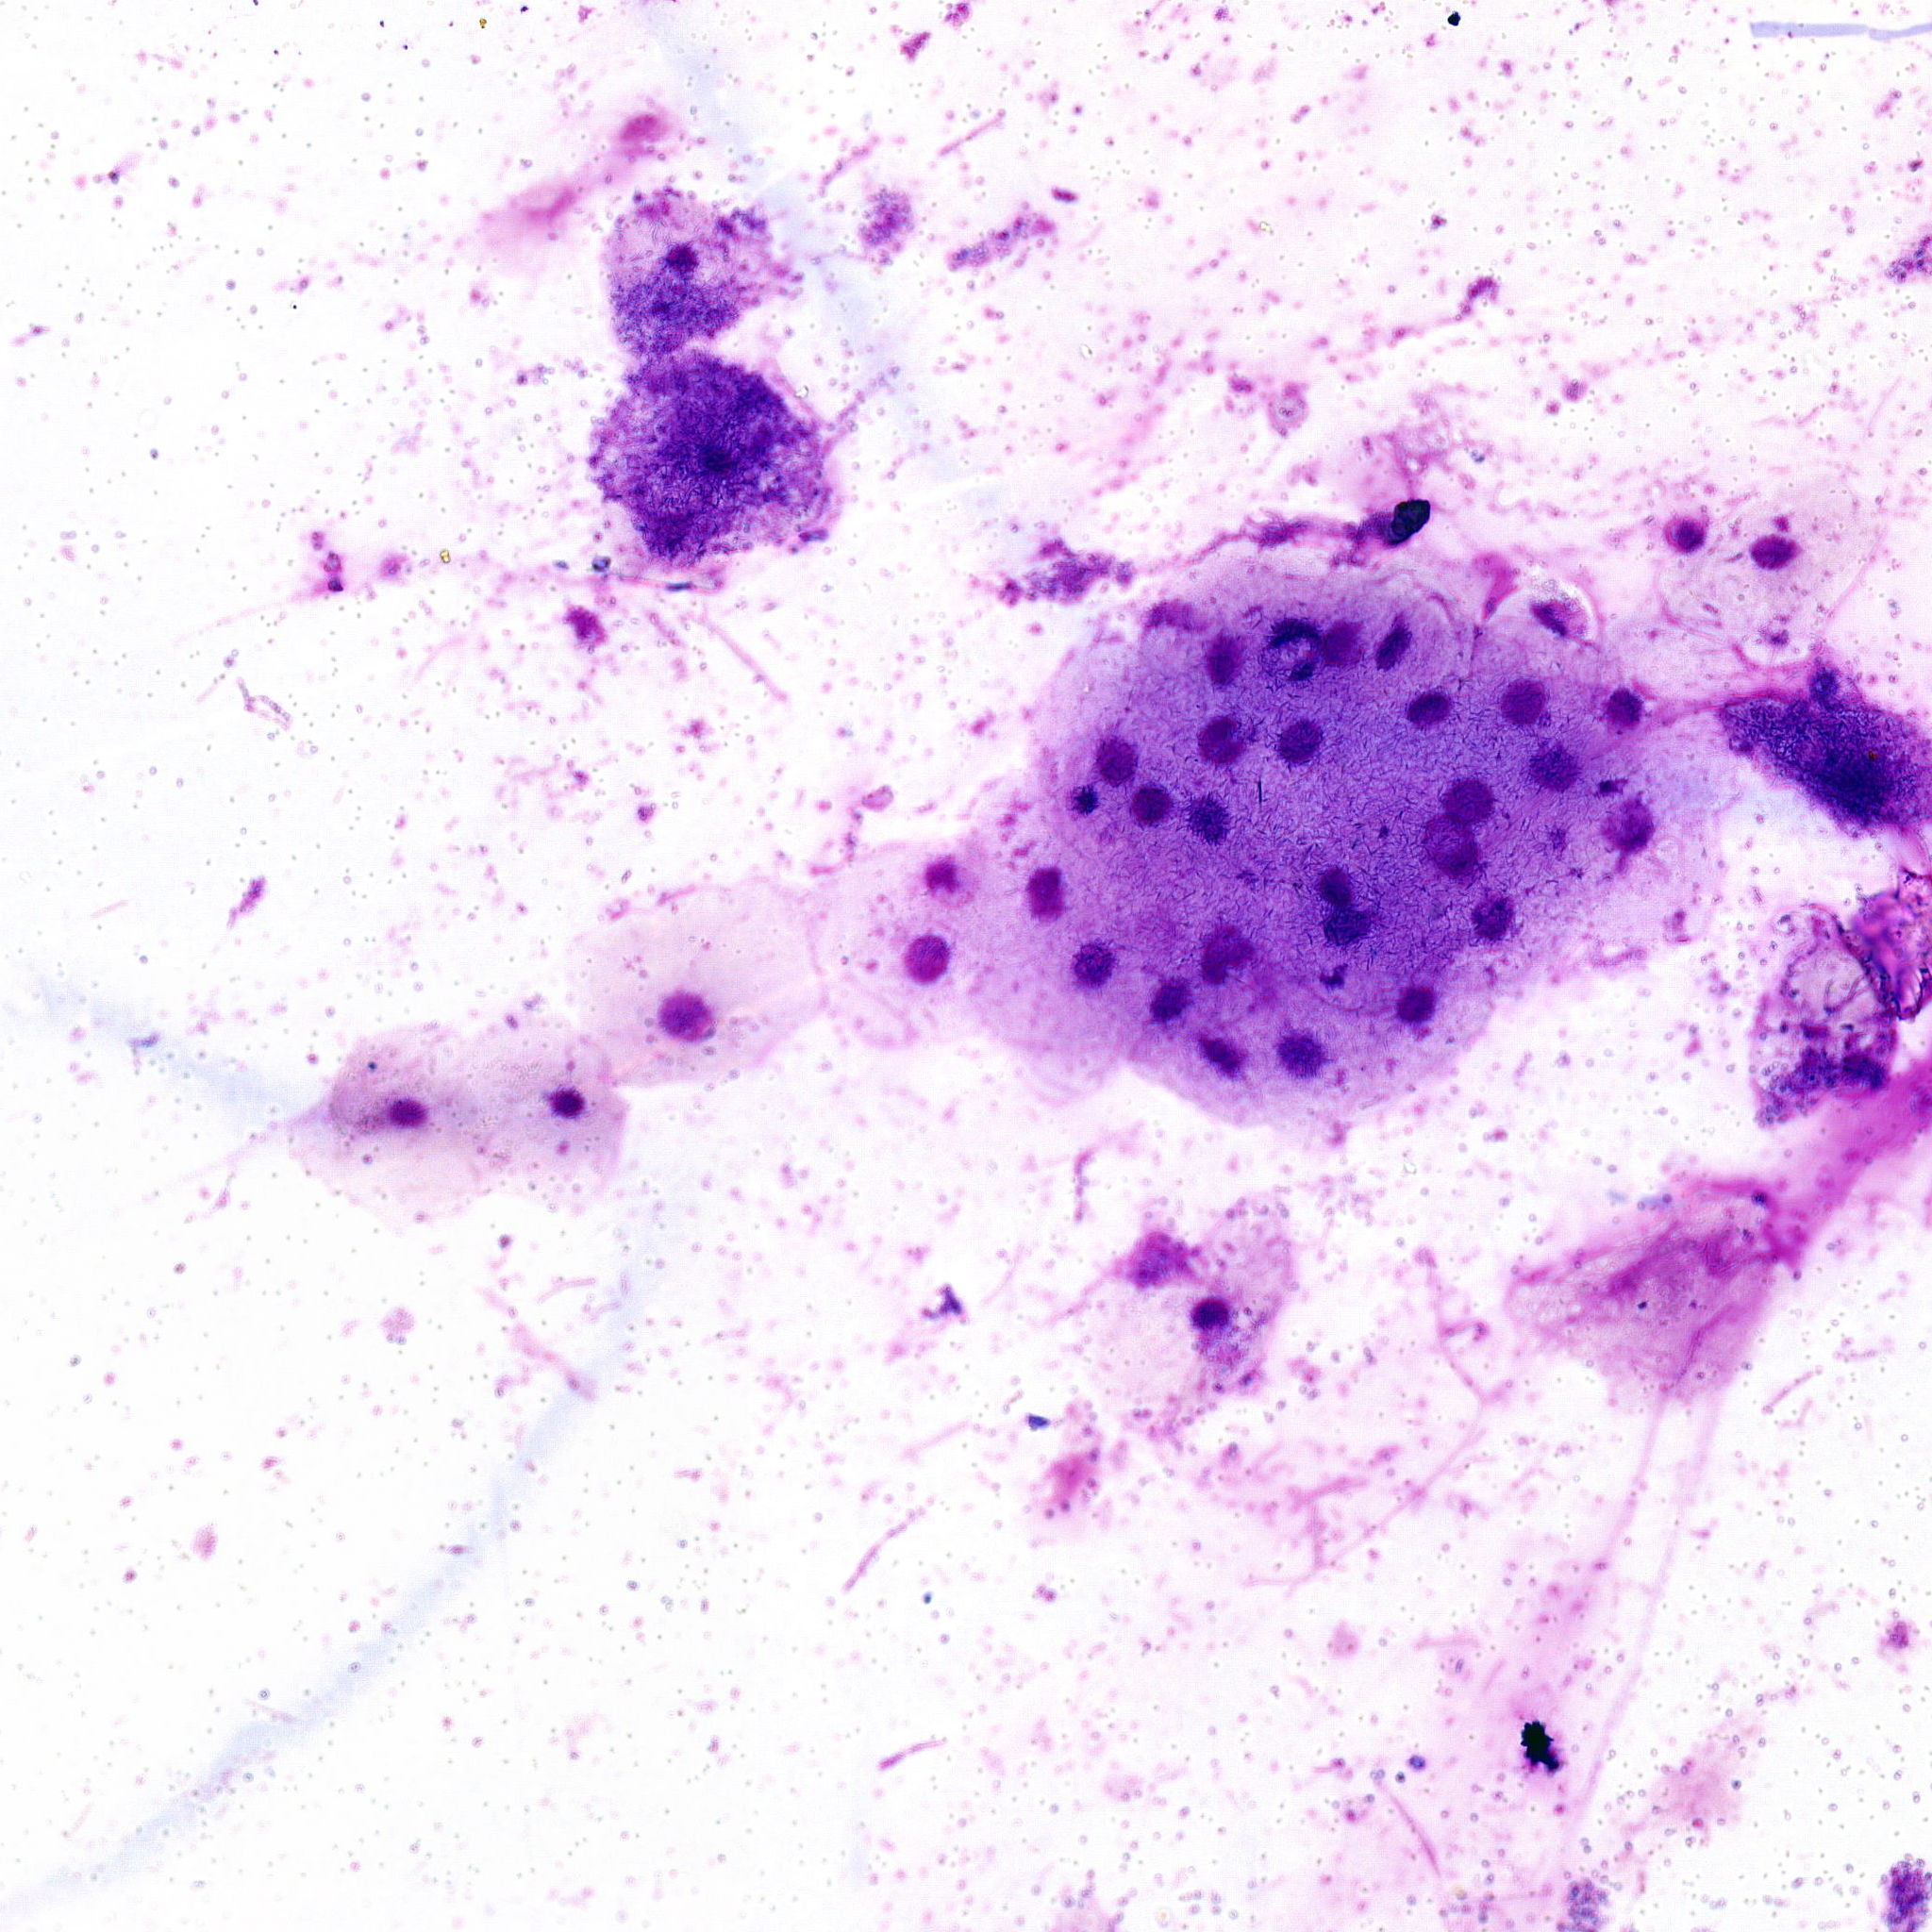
Oral exfoliative cytology (brush sample), MGG stain.
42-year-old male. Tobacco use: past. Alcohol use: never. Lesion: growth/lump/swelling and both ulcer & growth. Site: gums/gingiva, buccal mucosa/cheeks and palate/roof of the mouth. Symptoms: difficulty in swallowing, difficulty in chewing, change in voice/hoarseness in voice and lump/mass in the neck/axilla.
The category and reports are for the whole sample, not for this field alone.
Cytological category of the sample: II or III of IV, mild changes up to atypical or suspicious cells, not definitely malignant.
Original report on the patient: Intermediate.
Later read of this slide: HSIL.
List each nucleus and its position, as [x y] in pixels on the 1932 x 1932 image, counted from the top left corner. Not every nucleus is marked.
Nuclei: [1685 536]; [1775 552]; [1342 643]; [1226 659]; [1524 704]; [1624 709]; [1430 710]; [1299 741]; [1117 763]; [1552 769]; [1469 801]; [1151 805]; [1210 822]; [1628 826]; [1452 847]; [1046 894]; [1492 916]; [1348 927]; [928 960]; [1092 966]; [1169 999]; [685 1018]; [1300 1055]; [566 1104]; [408 1114]